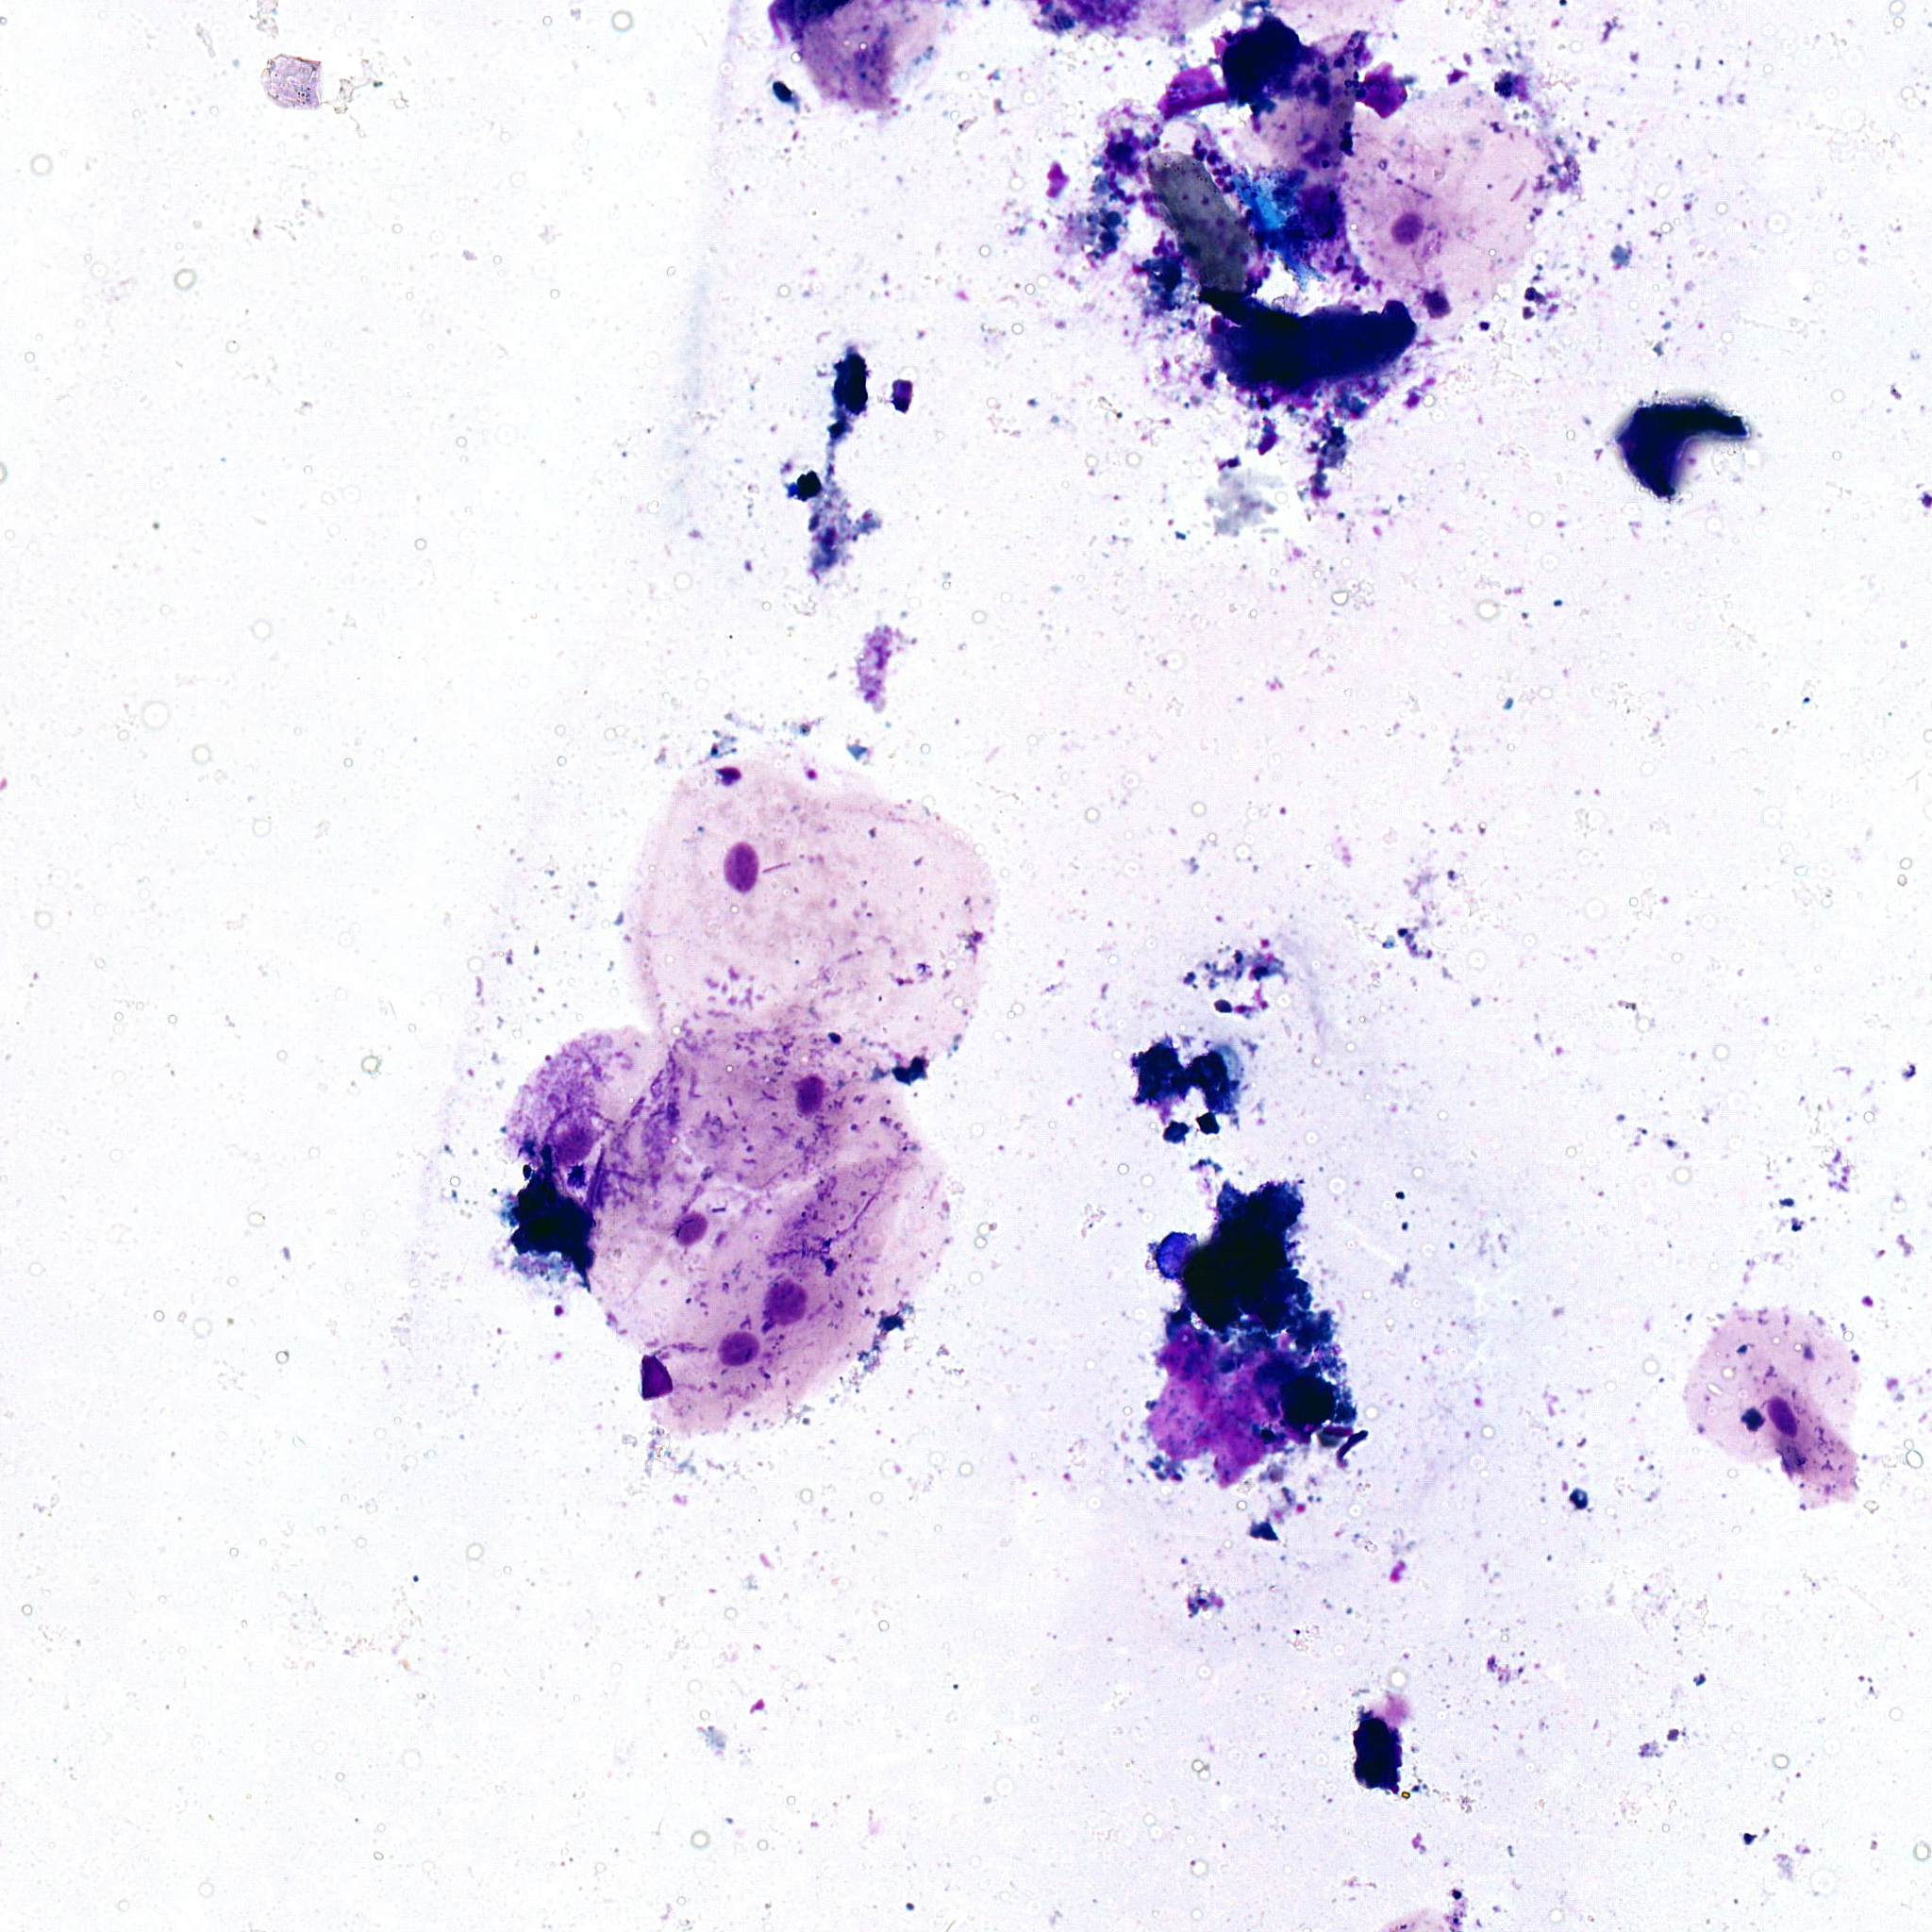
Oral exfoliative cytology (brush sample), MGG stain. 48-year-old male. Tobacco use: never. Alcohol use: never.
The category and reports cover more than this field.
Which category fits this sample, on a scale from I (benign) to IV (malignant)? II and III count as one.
Category I: normal or benign squamous epithelial cells, no cytological atypia.
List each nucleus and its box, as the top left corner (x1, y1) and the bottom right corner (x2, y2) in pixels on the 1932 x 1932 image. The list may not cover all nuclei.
Nuclei: x1=1391, y1=211, x2=1424, y2=247; x1=724, y1=841, x2=758, y2=892; x1=793, y1=1074, x2=825, y2=1117; x1=553, y1=1126, x2=595, y2=1165; x1=673, y1=1212, x2=708, y2=1247; x1=763, y1=1282, x2=808, y2=1325; x1=718, y1=1331, x2=758, y2=1367; x1=1765, y1=1394, x2=1799, y2=1437
Original report on the patient: Normal.
Later read of this slide: NILM.